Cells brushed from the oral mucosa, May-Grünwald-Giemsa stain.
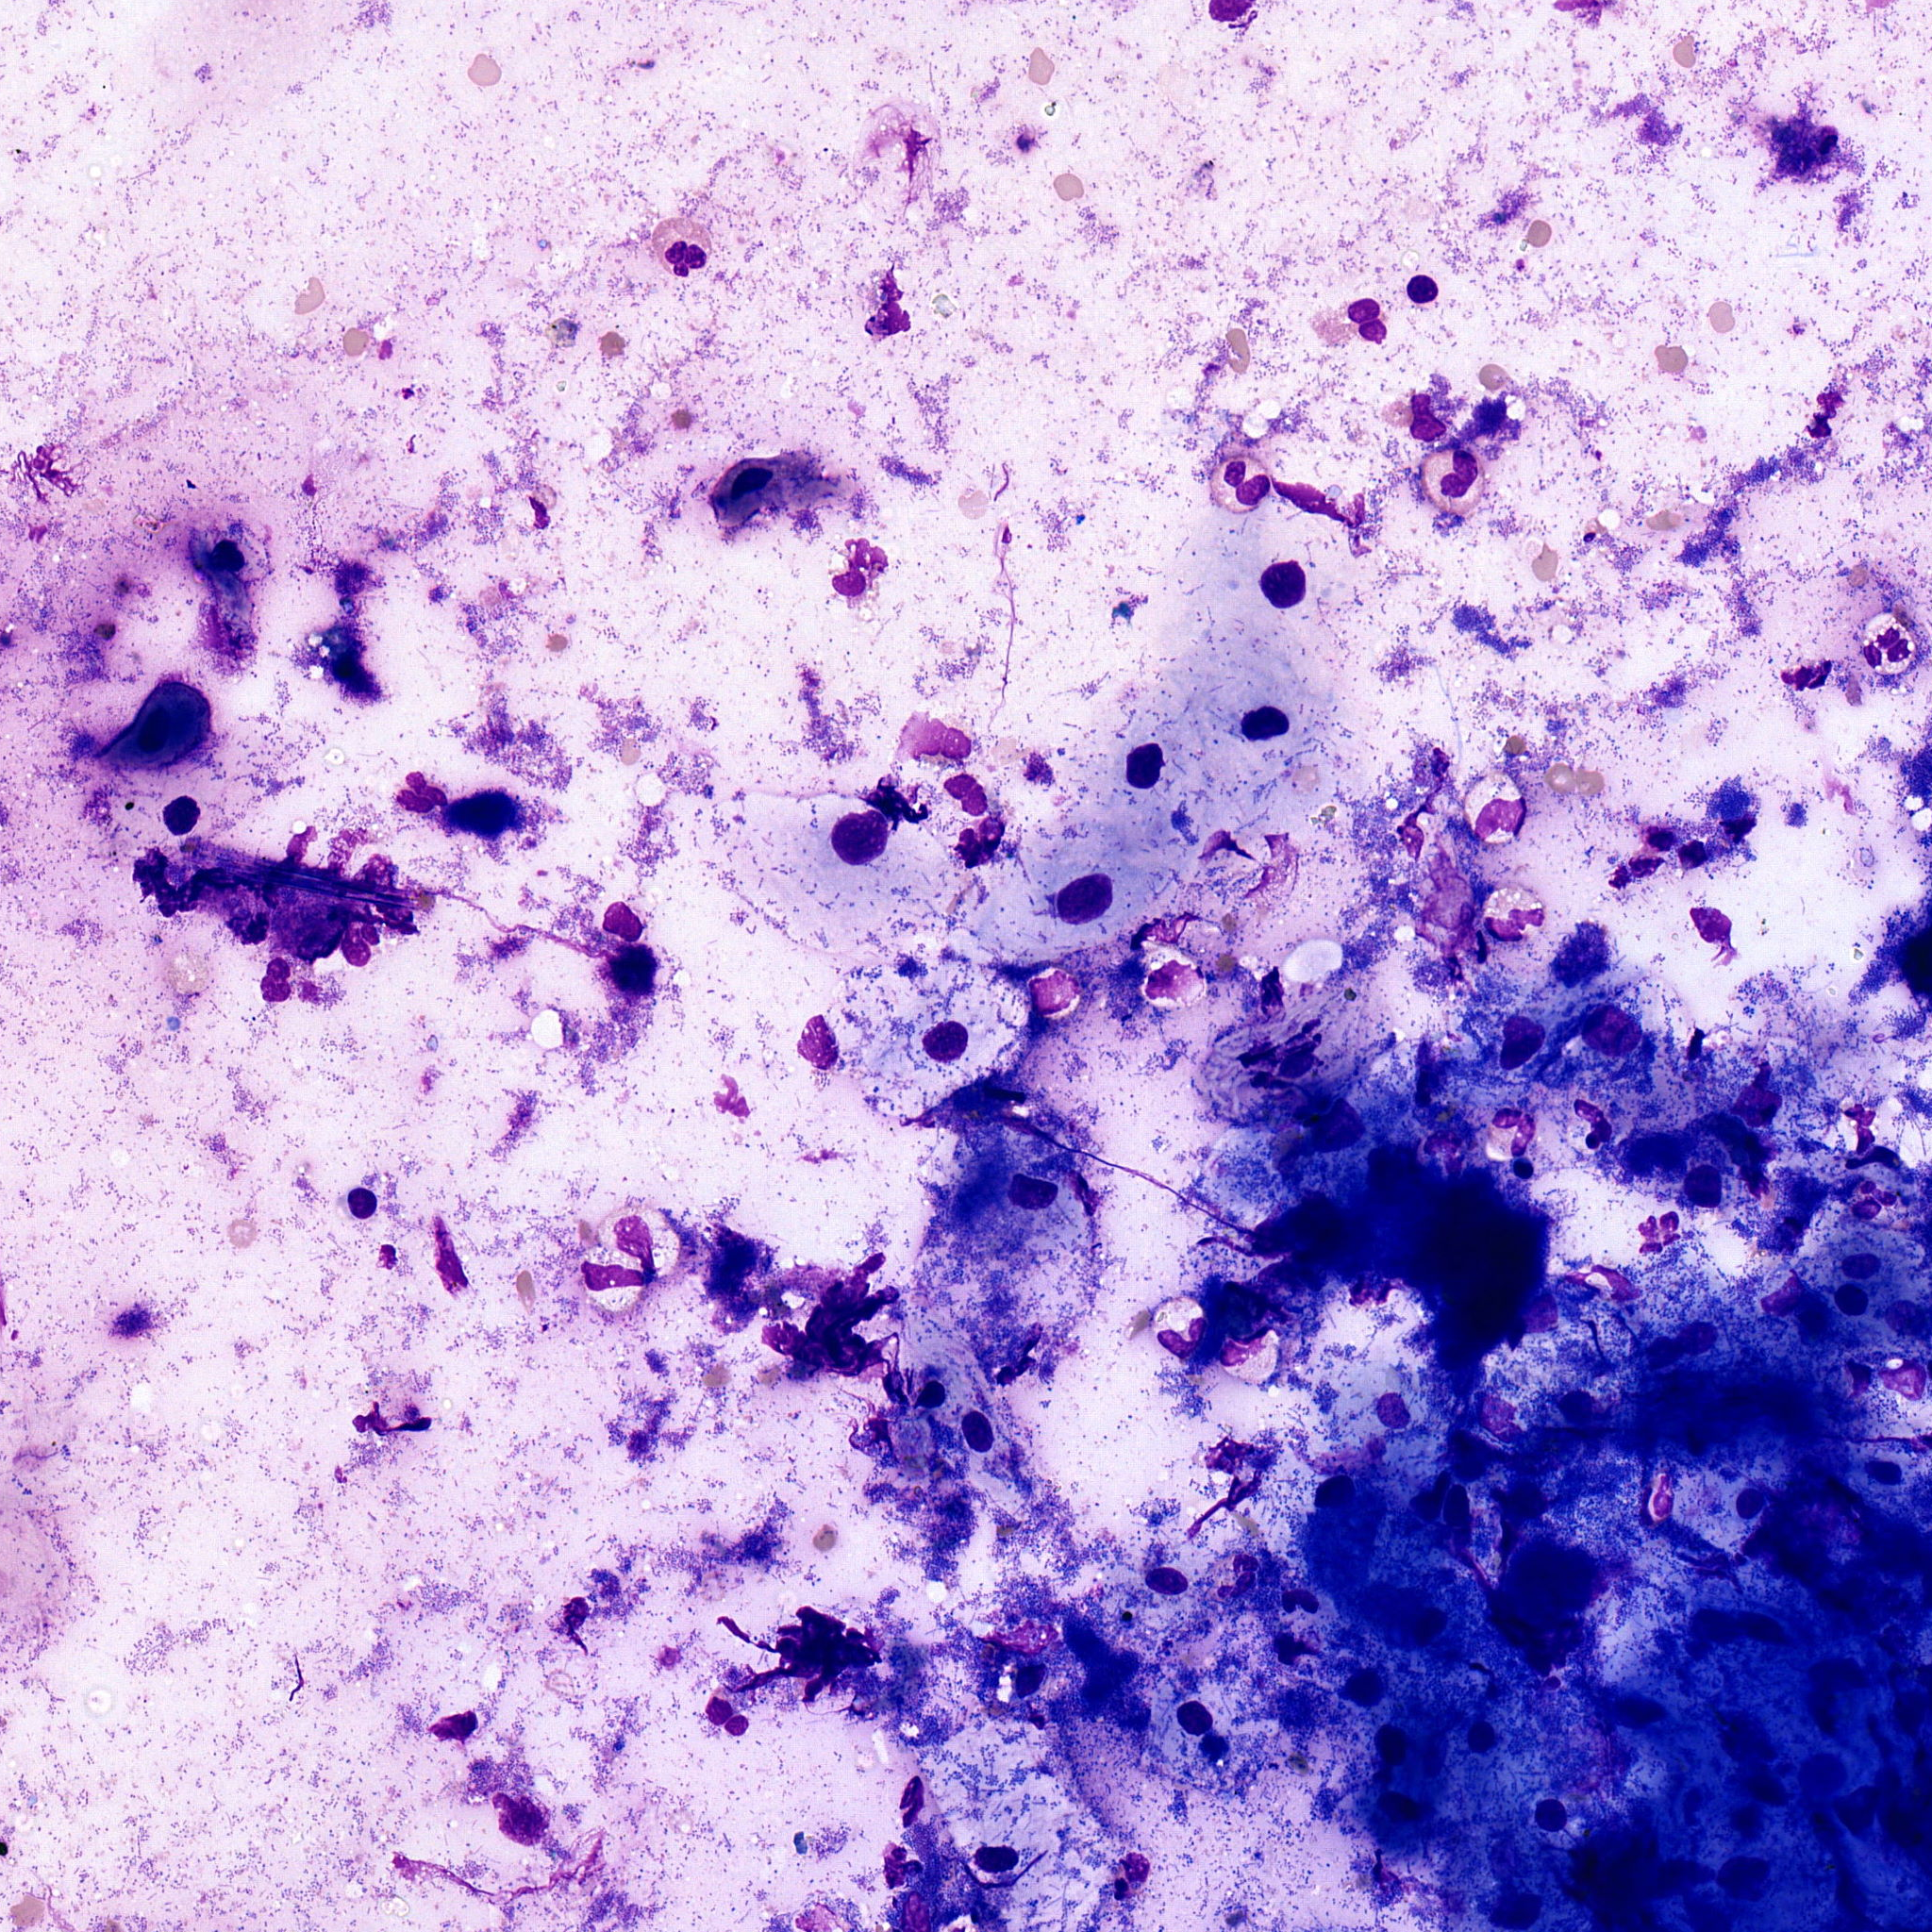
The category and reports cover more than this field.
The sample was graded category II or III on a scale from I to IV: changes from mild to suspicious, short of a definite malignant diagnosis.
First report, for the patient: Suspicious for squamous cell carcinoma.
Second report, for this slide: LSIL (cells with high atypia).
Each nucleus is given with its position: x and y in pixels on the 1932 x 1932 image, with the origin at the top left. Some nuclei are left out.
Nuclei: x=1282, y=584; x=1264, y=723; x=1145, y=765; x=859, y=837; x=1084, y=899; x=944, y=1041; x=1757, y=1108; x=1702, y=1187; x=1032, y=1191; x=1861, y=1266; x=1851, y=1300; x=1906, y=1318; x=1698, y=1337; x=1392, y=1410; x=1884, y=1473; x=1334, y=1491; x=1750, y=1503; x=1166, y=1581; x=1030, y=1680; x=1364, y=1687; x=1194, y=1718; x=1481, y=1736; x=1390, y=1745; x=1401, y=1807; x=1550, y=1815; x=997, y=1859